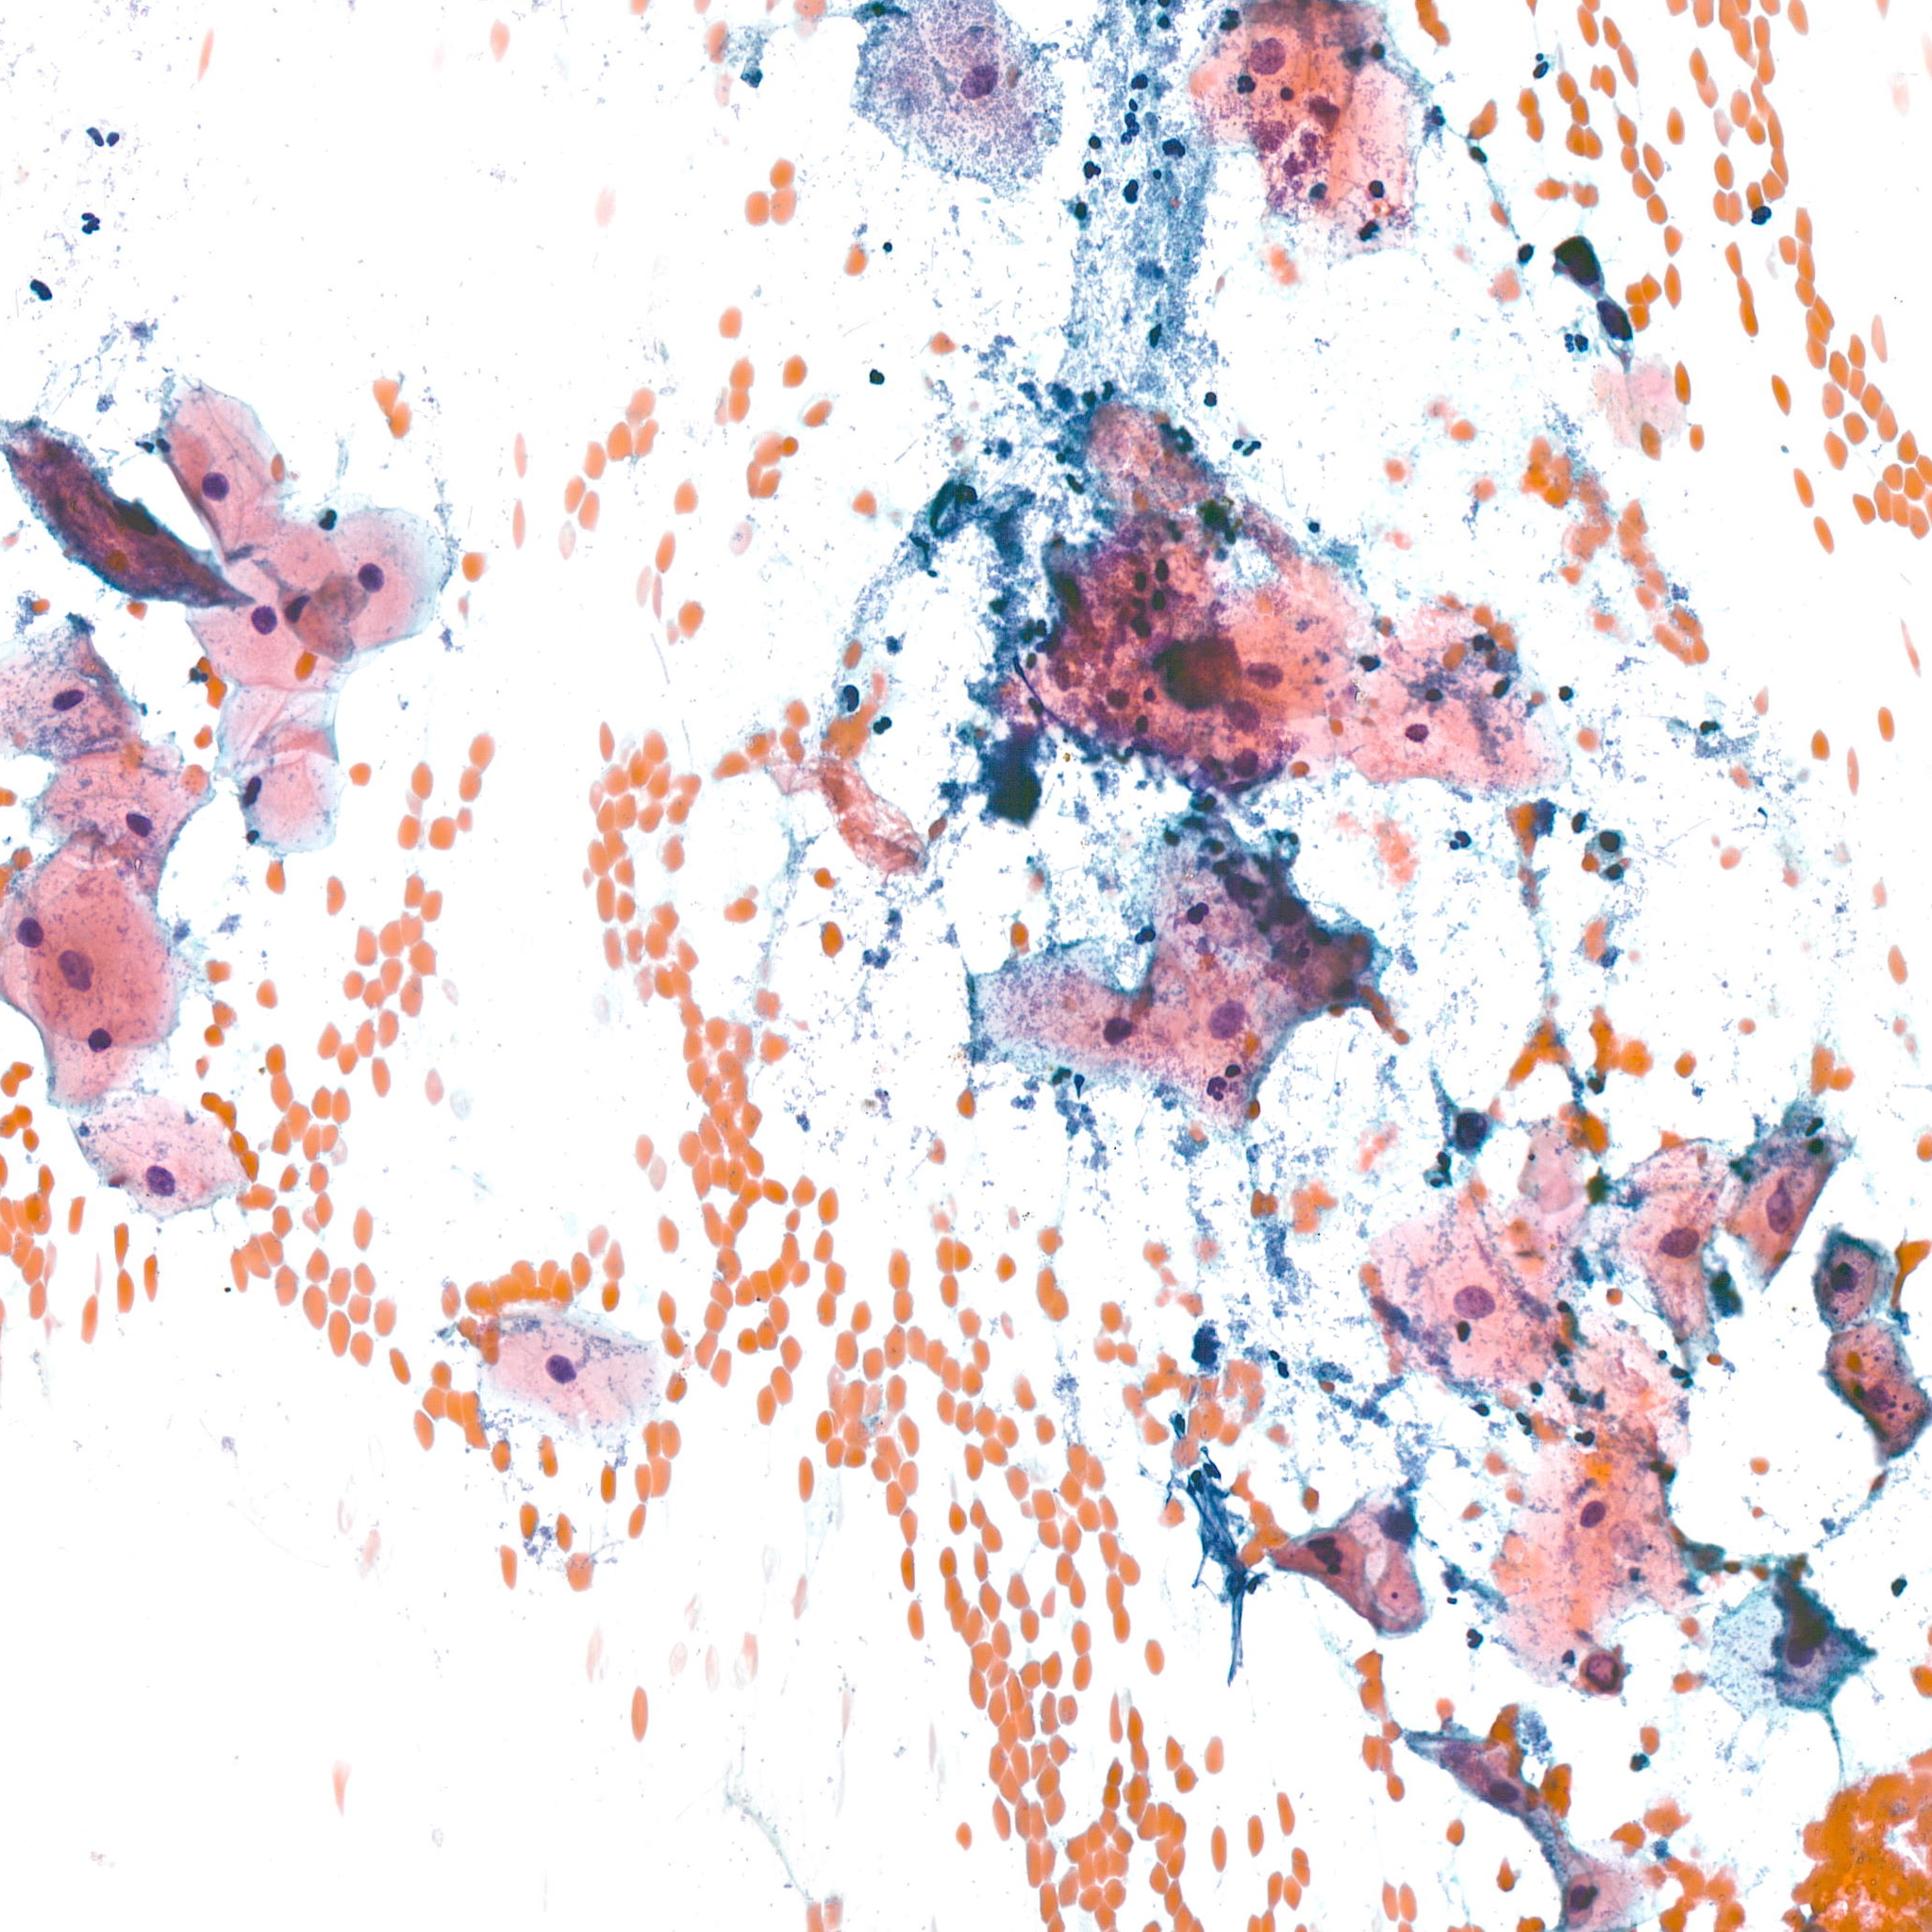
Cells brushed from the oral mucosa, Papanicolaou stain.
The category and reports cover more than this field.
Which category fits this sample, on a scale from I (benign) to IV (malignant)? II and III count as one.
Category II or III: changes from mild to suspicious, short of a definite malignant diagnosis.
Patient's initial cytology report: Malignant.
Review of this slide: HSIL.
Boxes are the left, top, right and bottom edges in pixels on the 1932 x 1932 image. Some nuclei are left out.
Nuclei: left=1249, top=38, right=1285, bottom=74; left=960, top=63, right=998, bottom=99; left=1307, top=96, right=1341, bottom=130; left=202, top=472, right=229, bottom=500; left=114, top=501, right=157, bottom=534; left=357, top=563, right=385, bottom=591; left=284, top=594, right=309, bottom=624; left=250, top=606, right=277, bottom=634; left=1245, top=662, right=1283, bottom=689; left=1107, top=689, right=1130, bottom=709; left=52, top=689, right=85, bottom=711; left=1224, top=699, right=1260, bottom=730; left=1405, top=723, right=1428, bottom=742; left=1230, top=749, right=1258, bottom=782; left=242, top=775, right=263, bottom=805; left=125, top=811, right=153, bottom=837; left=1224, top=874, right=1265, bottom=907; left=1269, top=897, right=1307, bottom=925; left=16, top=918, right=43, bottom=947; left=59, top=953, right=93, bottom=990; left=1208, top=1001, right=1245, bottom=1039; left=1103, top=1016, right=1134, bottom=1045; left=87, top=1027, right=112, bottom=1051; left=144, top=1165, right=175, bottom=1196; left=1768, top=1177, right=1792, bottom=1231; left=1658, top=1226, right=1702, bottom=1258; left=1833, top=1264, right=1858, bottom=1291; left=1454, top=1285, right=1494, bottom=1318; left=545, top=1354, right=576, bottom=1383; left=1579, top=1500, right=1606, bottom=1527; left=1609, top=1522, right=1643, bottom=1560; left=1308, top=1537, right=1341, bottom=1564; left=1787, top=1640, right=1815, bottom=1668; left=1584, top=1656, right=1618, bottom=1689; left=1491, top=1780, right=1519, bottom=1803; left=1569, top=1886, right=1596, bottom=1914